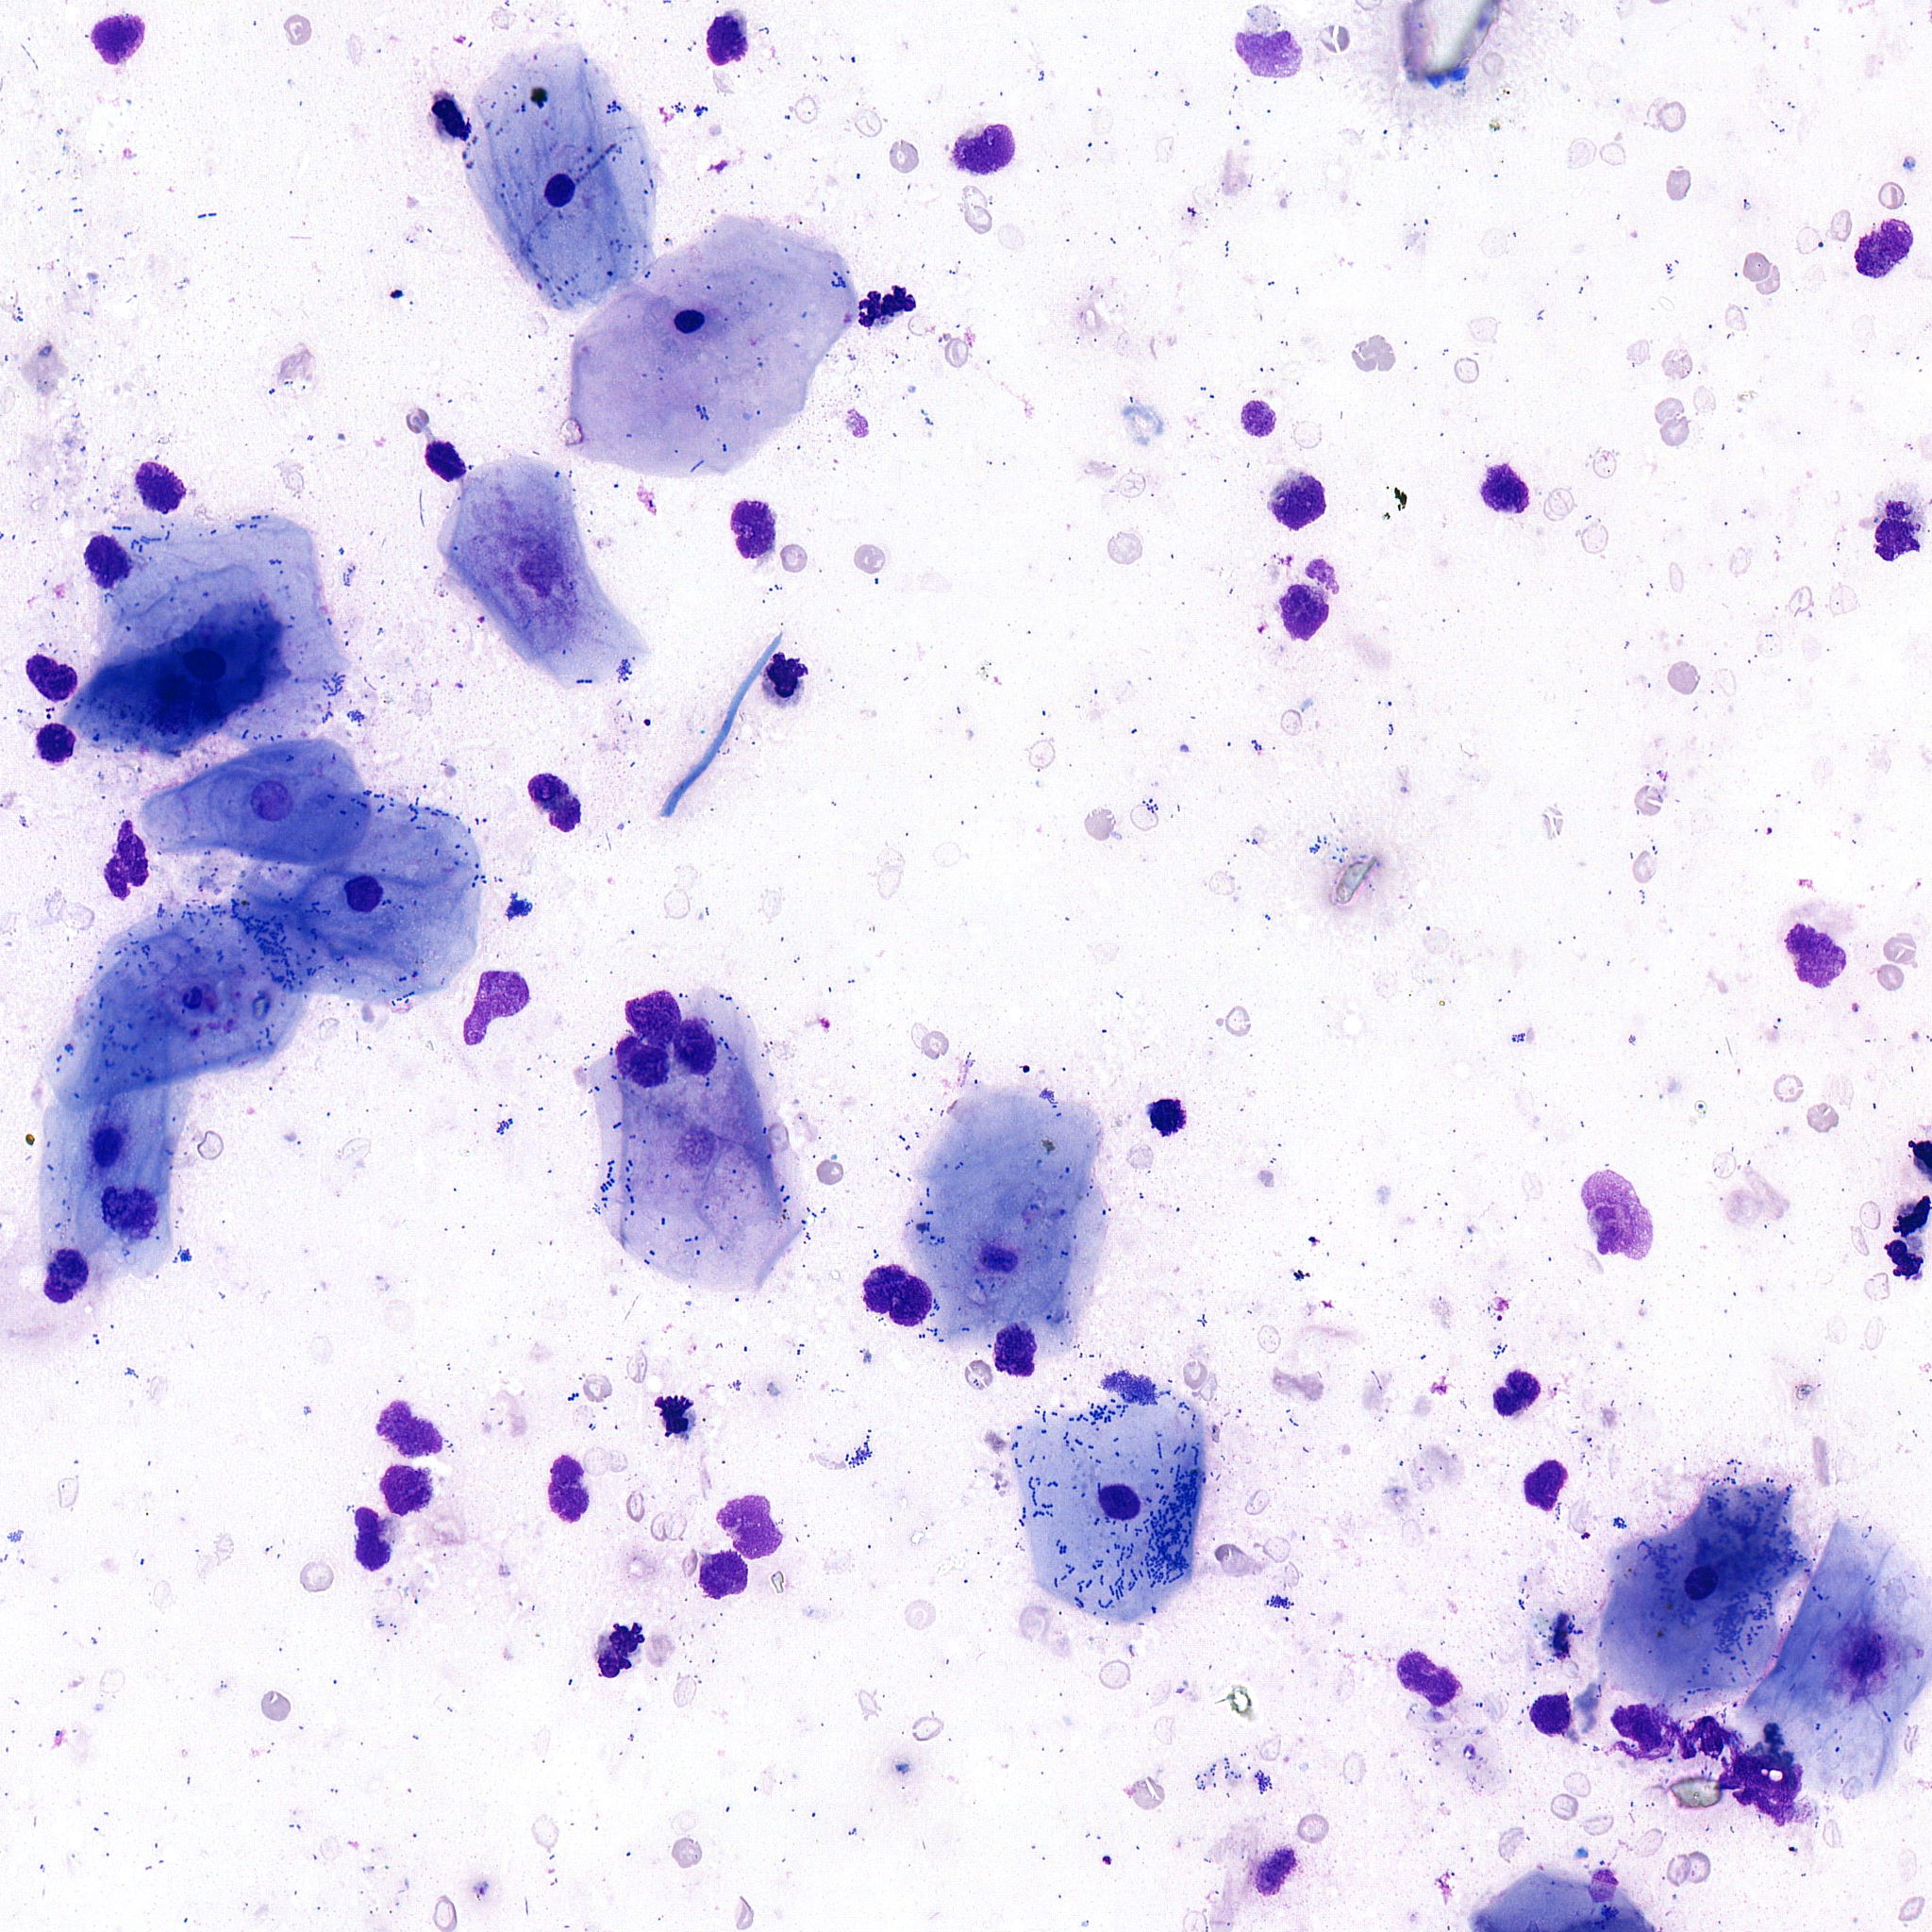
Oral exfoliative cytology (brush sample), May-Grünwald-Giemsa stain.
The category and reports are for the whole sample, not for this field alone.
The sample was graded category I on a scale from I to IV: benign squamous cells without atypia.
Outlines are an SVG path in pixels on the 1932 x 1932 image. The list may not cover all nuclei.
1. Nucleus: d="M543 188L544 199L551 206L561 208L571 200L575 190V183L567 175L559 173L552 176Z"
2. Nucleus: d="M675 318V325L683 333H691L700 329L705 321V317L701 312L692 309L682 310Z"
3. Nucleus: d="M520 564V573L539 591H546L558 577V564L546 553L531 554L525 557Z"
4. Nucleus: d="M183 656V664L189 672L203 680L215 681L221 678L225 673V658L215 651L192 649Z"
5. Nucleus: d="M249 796L251 808L261 819L267 821H281L285 819L291 811L294 802L292 794L280 782L272 780H265L258 784L251 791Z"
6. Nucleus: d="M342 885V891L347 905L357 911H369L375 908L383 893L382 887L373 876H358Z"
7. Nucleus: d="M183 996V1004L187 1008L197 1009L200 1007L202 991L198 988H192Z"
8. Nucleus: d="M680 1144V1160L685 1165L707 1166L713 1159V1141L710 1133L705 1127H691L685 1133Z"
9. Nucleus: d="M93 1139L94 1155L98 1164L103 1168H110L115 1162L121 1148V1137L118 1131L114 1127H108L98 1133Z"
10. Nucleus: d="M978 1255V1262L985 1268L996 1273L1008 1274L1018 1264L1016 1256L997 1245H987Z"
11. Nucleus: d="M1099 1495L1100 1506L1108 1517L1122 1521L1131 1520L1141 1510V1504L1137 1494L1124 1484L1110 1485L1105 1488Z"
12. Nucleus: d="M1685 1581L1687 1596L1692 1600H1700L1716 1591L1718 1575L1715 1569L1711 1567L1698 1566L1690 1573Z"
First report, for the patient: Absence of atypical or abnormal cells.
Second report, for this slide: NILM.